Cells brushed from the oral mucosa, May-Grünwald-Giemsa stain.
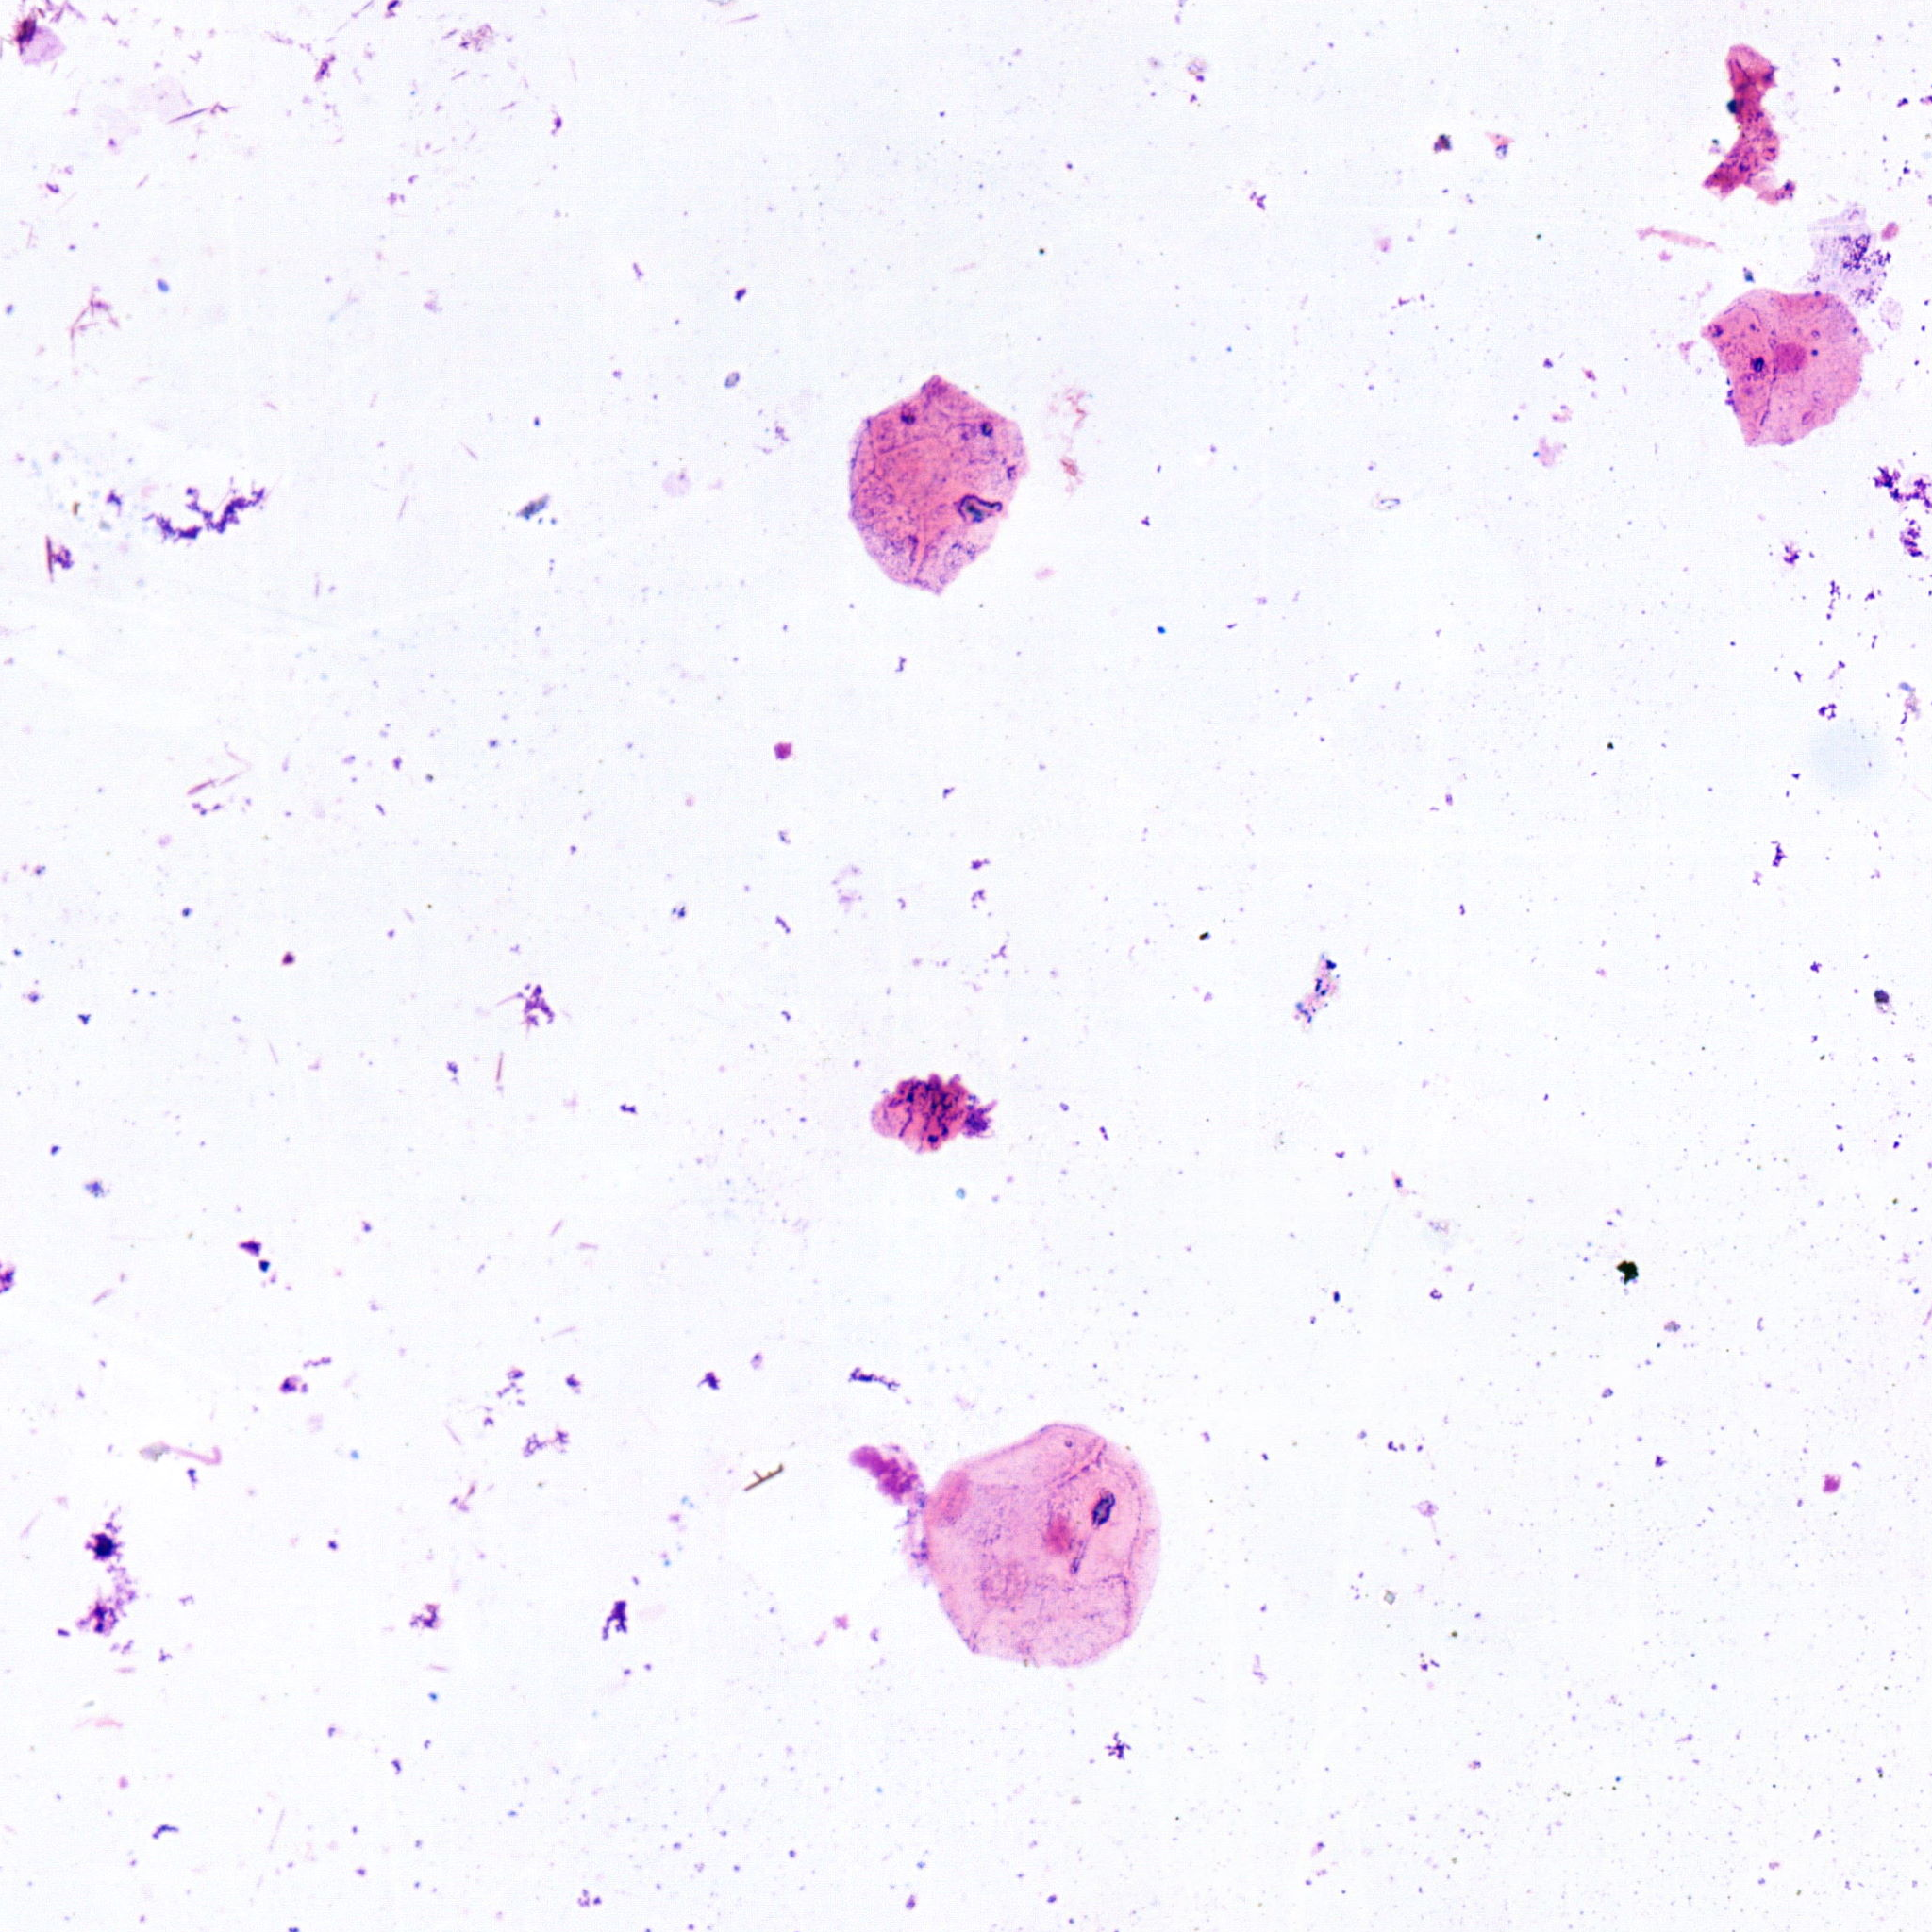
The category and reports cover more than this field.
Cytological category of the sample: I of IV, benign squamous cells without atypia.
Original report on the patient: Normal.
Later read of this slide: NILM.
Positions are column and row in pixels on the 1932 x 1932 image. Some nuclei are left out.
Nuclei: column 1789, row 358; column 1062, row 1535